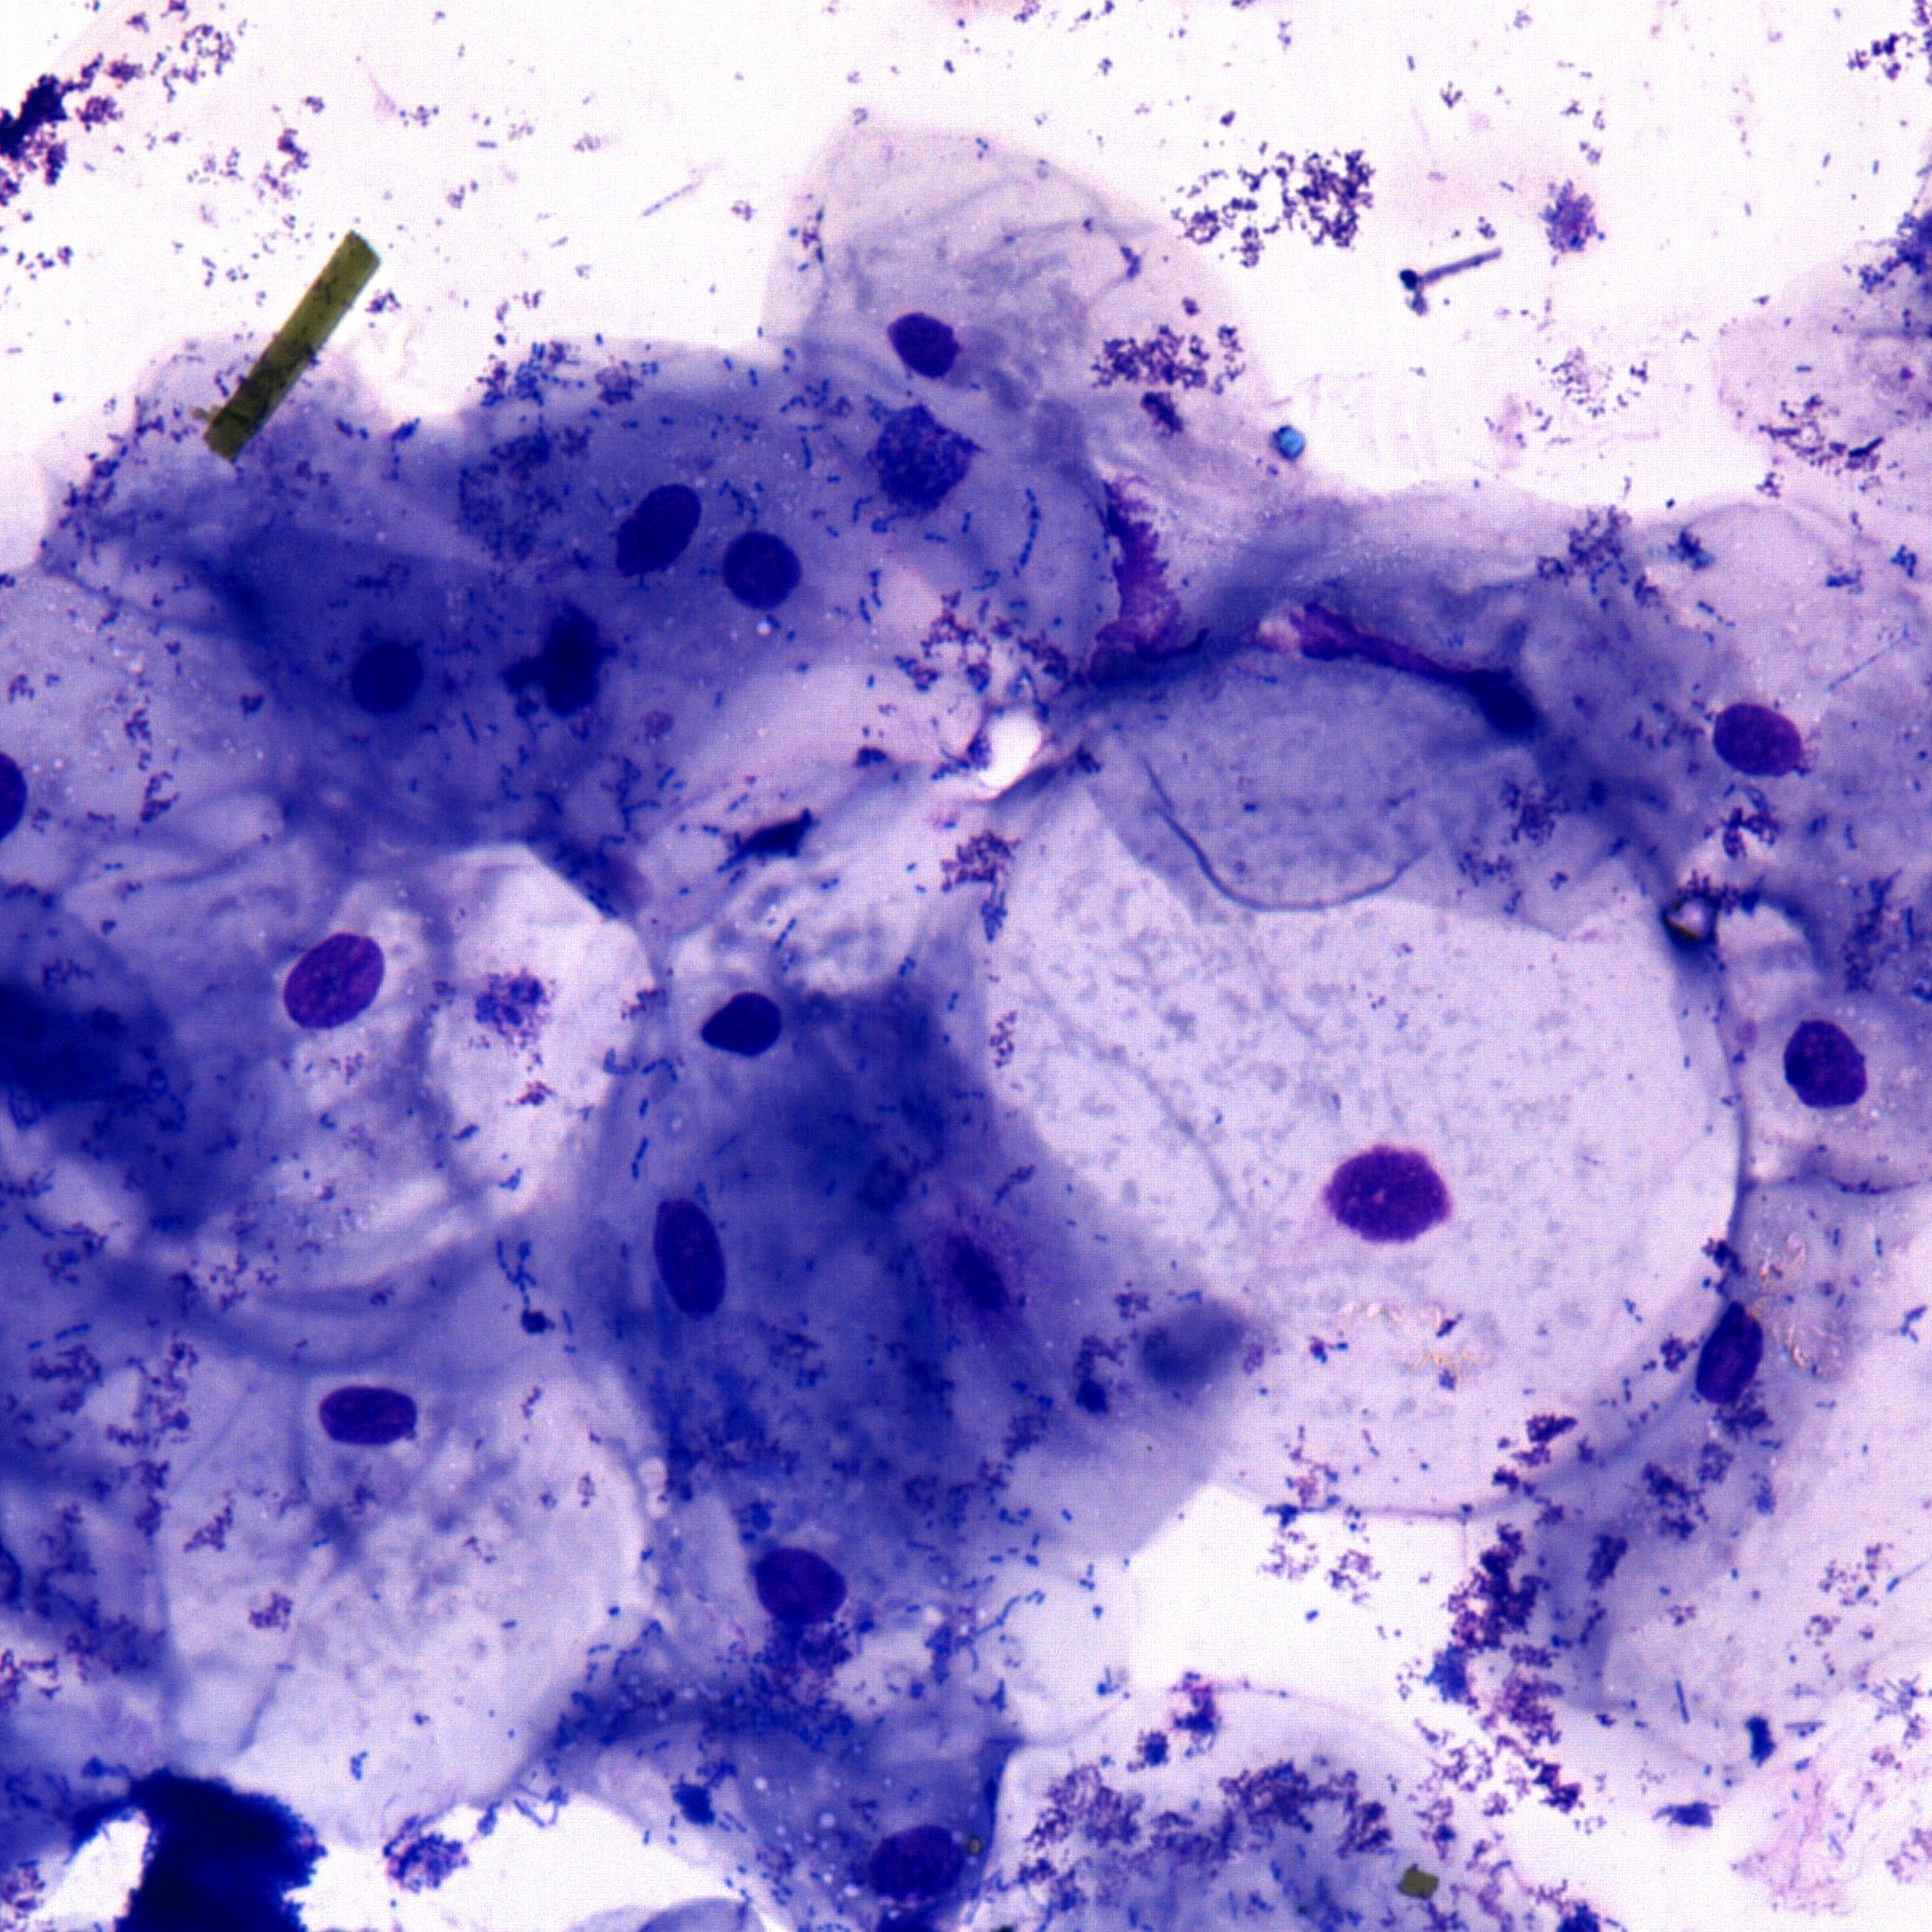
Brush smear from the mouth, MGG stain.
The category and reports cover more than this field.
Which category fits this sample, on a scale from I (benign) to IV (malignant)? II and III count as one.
Category I: benign squamous cells without atypia.
First report, for the patient: Normal.
Second report, for this slide: NILM.
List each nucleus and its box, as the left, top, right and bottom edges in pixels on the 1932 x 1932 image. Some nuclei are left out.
Nuclei: left=887, top=312, right=959, bottom=377; left=883, top=406, right=976, bottom=511; left=615, top=485, right=701, bottom=575; left=720, top=531, right=801, bottom=611; left=354, top=647, right=419, bottom=709; left=1712, top=702, right=1807, bottom=775; left=283, top=932, right=384, bottom=1028; left=702, top=995, right=779, bottom=1054; left=1783, top=1019, right=1867, bottom=1108; left=1323, top=1145, right=1450, bottom=1242; left=658, top=1201, right=726, bottom=1314; left=1141, top=1302, right=1244, bottom=1391; left=1695, top=1302, right=1763, bottom=1405; left=318, top=1385, right=417, bottom=1446; left=753, top=1546, right=846, bottom=1633; left=866, top=1824, right=965, bottom=1905